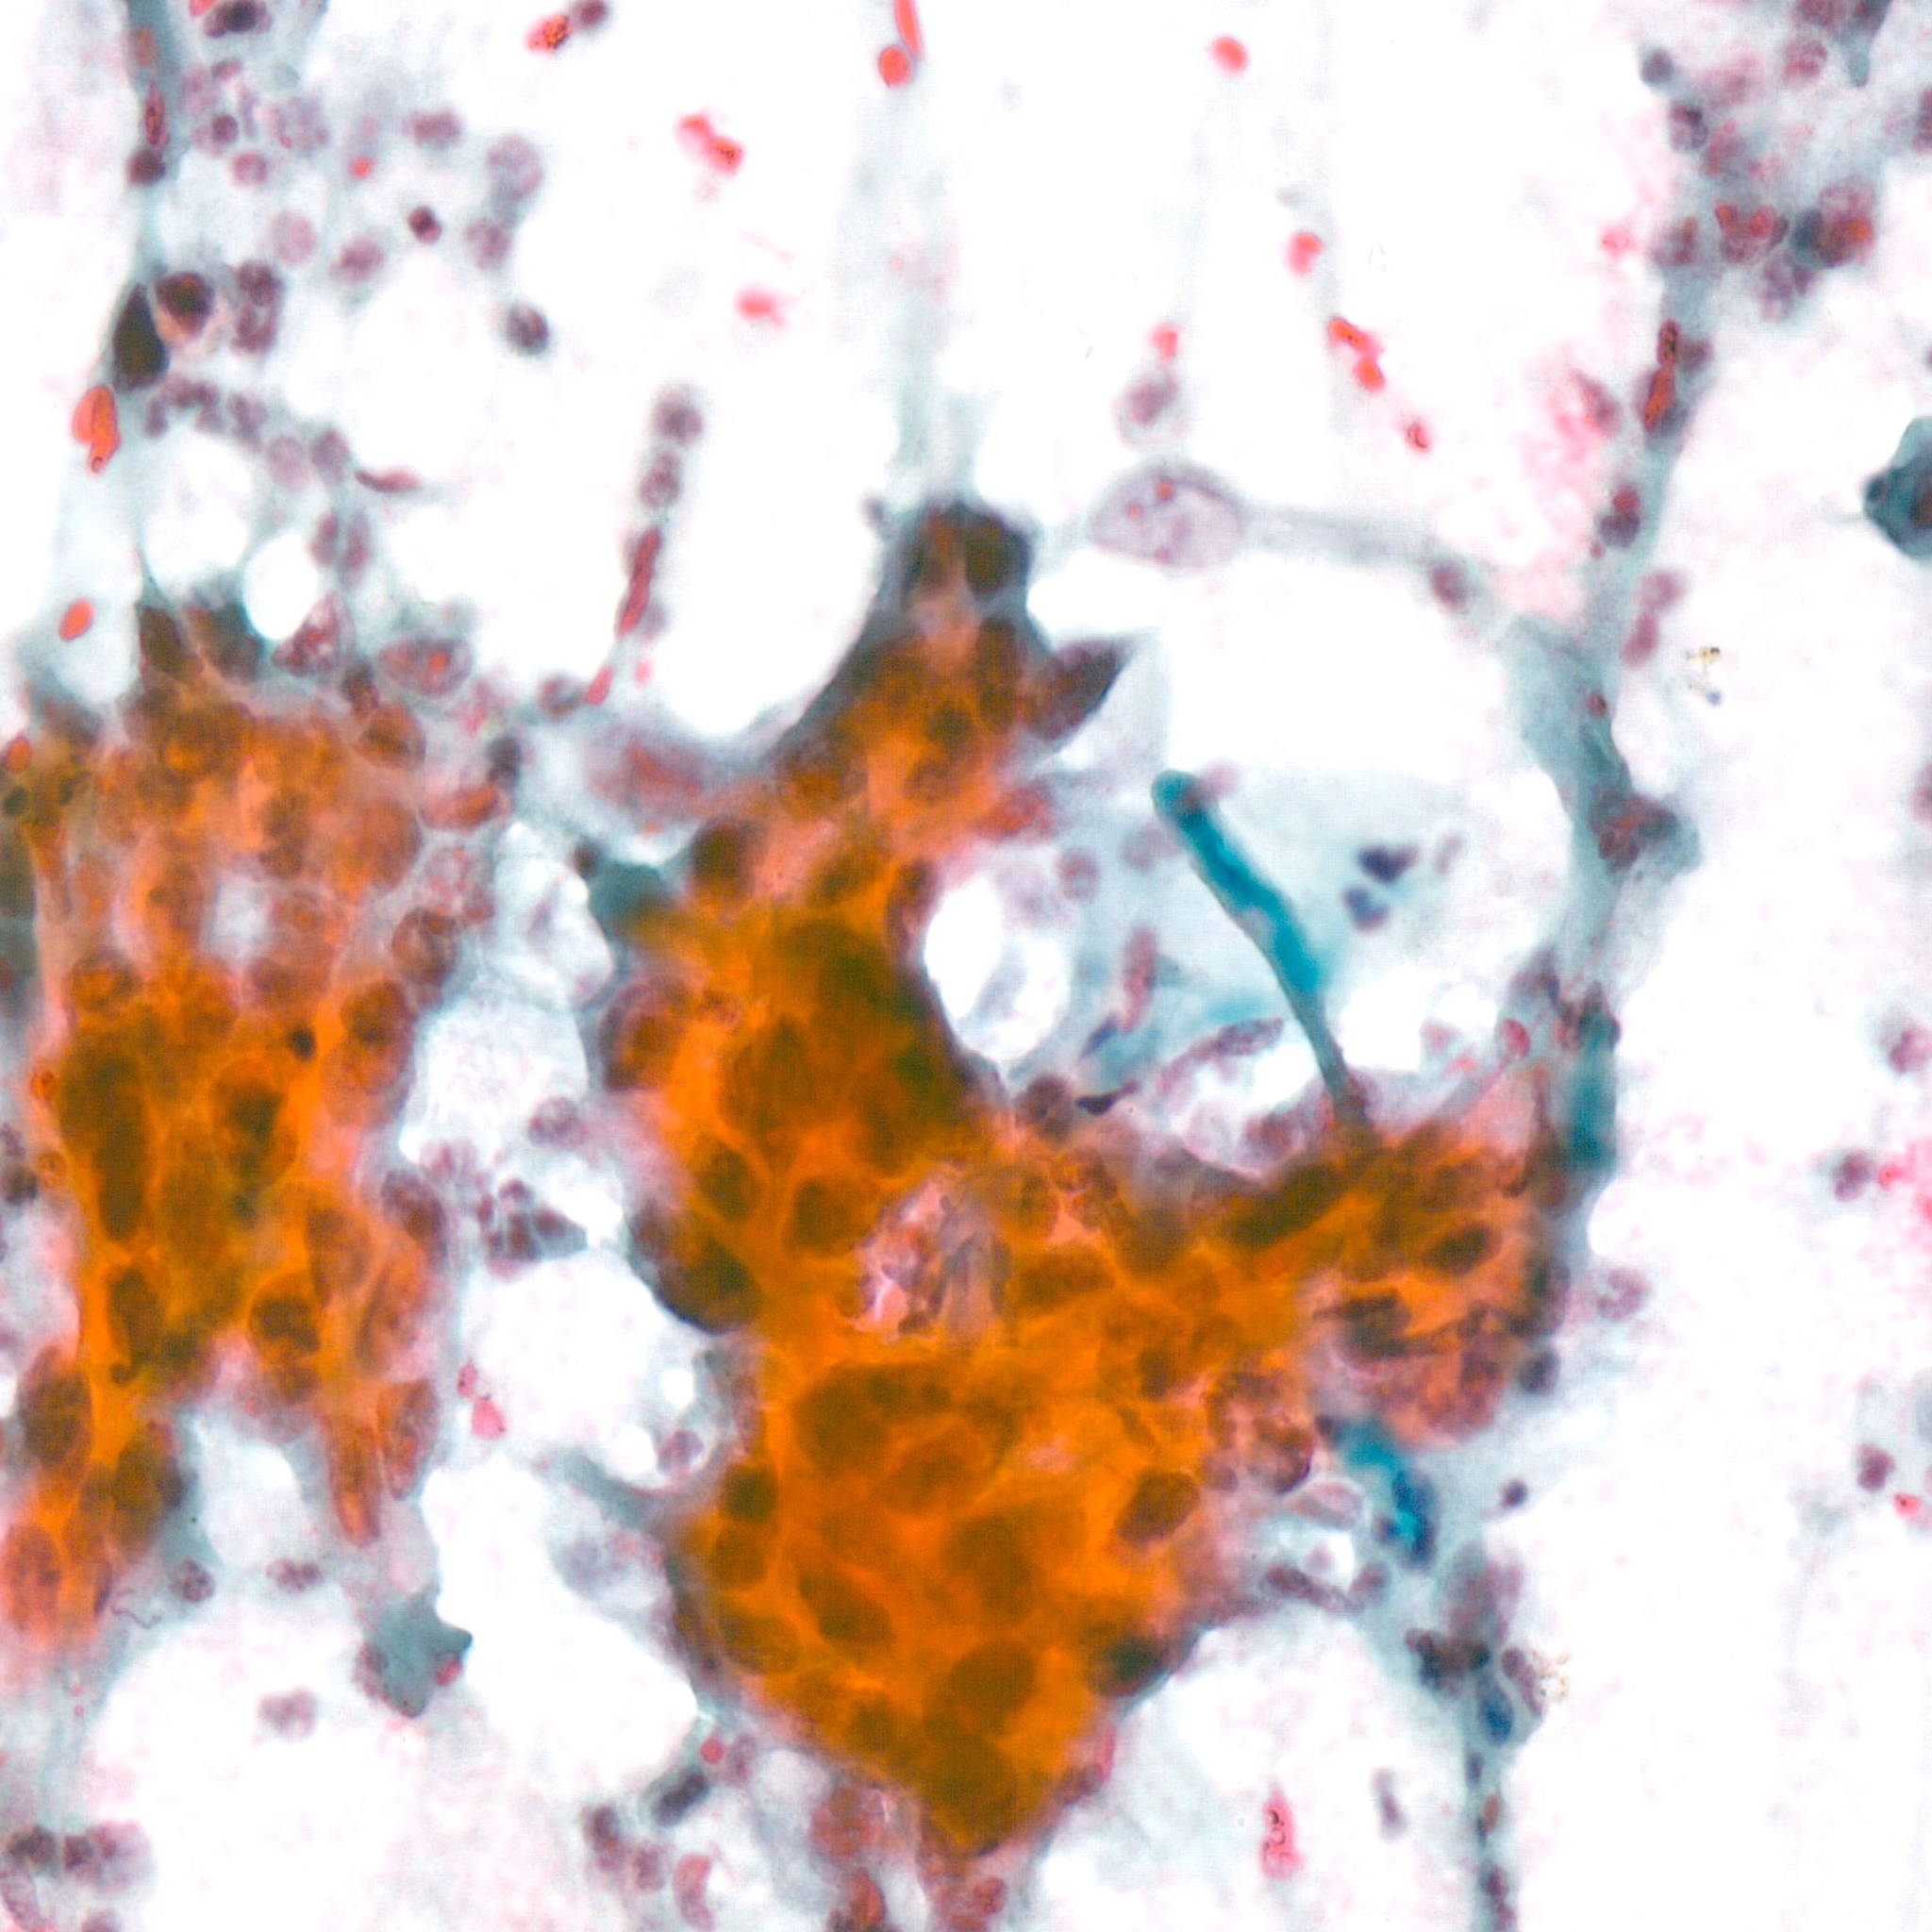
Oral brush cytology, Pap stain.
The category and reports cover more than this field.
Cytological category of the sample: IV of IV, malignant cells.
First report, for the patient: Squamous cell carcinoma.
Second report, for this slide: Cell scant, binucleation, crumpled chromatin visible; SCC.
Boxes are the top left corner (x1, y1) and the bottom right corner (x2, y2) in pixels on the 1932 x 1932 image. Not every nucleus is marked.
Nuclei: x1=970, y1=521, x2=1008, y2=598; x1=271, y1=592, x2=349, y2=674; x1=189, y1=603, x2=259, y2=684; x1=142, y1=608, x2=202, y2=680; x1=381, y1=638, x2=475, y2=699; x1=979, y1=619, x2=1019, y2=737; x1=1023, y1=642, x2=1118, y2=740; x1=358, y1=702, x2=428, y2=773; x1=159, y1=710, x2=234, y2=783; x1=780, y1=733, x2=869, y2=824; x1=425, y1=785, x2=499, y2=827; x1=328, y1=801, x2=419, y2=903; x1=698, y1=823, x2=770, y2=886; x1=804, y1=826, x2=888, y2=913; x1=392, y1=907, x2=459, y2=982; x1=67, y1=950, x2=132, y2=1013; x1=185, y1=957, x2=239, y2=1052; x1=342, y1=981, x2=415, y2=1043; x1=599, y1=975, x2=690, y2=1091; x1=208, y1=1058, x2=299, y2=1180; x1=86, y1=1054, x2=151, y2=1234; x1=689, y1=1134, x2=762, y2=1226; x1=163, y1=1120, x2=222, y2=1269; x1=1224, y1=1165, x2=1349, y2=1256; x1=787, y1=1174, x2=865, y2=1256; x1=1421, y1=1224, x2=1503, y2=1277; x1=1006, y1=1241, x2=1118, y2=1317; x1=655, y1=1234, x2=754, y2=1337; x1=1513, y1=1255, x2=1573, y2=1341; x1=249, y1=1267, x2=321, y2=1359; x1=112, y1=1273, x2=164, y2=1363; x1=1323, y1=1292, x2=1408, y2=1367; x1=1141, y1=1351, x2=1180, y2=1400; x1=799, y1=1362, x2=951, y2=1473; x1=27, y1=1362, x2=91, y2=1501; x1=880, y1=1401, x2=1008, y2=1512; x1=724, y1=1464, x2=777, y2=1516; x1=111, y1=1426, x2=180, y2=1579; x1=1112, y1=1475, x2=1200, y2=1541; x1=711, y1=1518, x2=781, y2=1587; x1=949, y1=1520, x2=1037, y2=1635; x1=0, y1=1521, x2=61, y2=1646; x1=797, y1=1546, x2=893, y2=1645; x1=713, y1=1602, x2=801, y2=1673; x1=1087, y1=1635, x2=1168, y2=1697; x1=958, y1=1645, x2=1031, y2=1728; x1=931, y1=1742, x2=1021, y2=1833